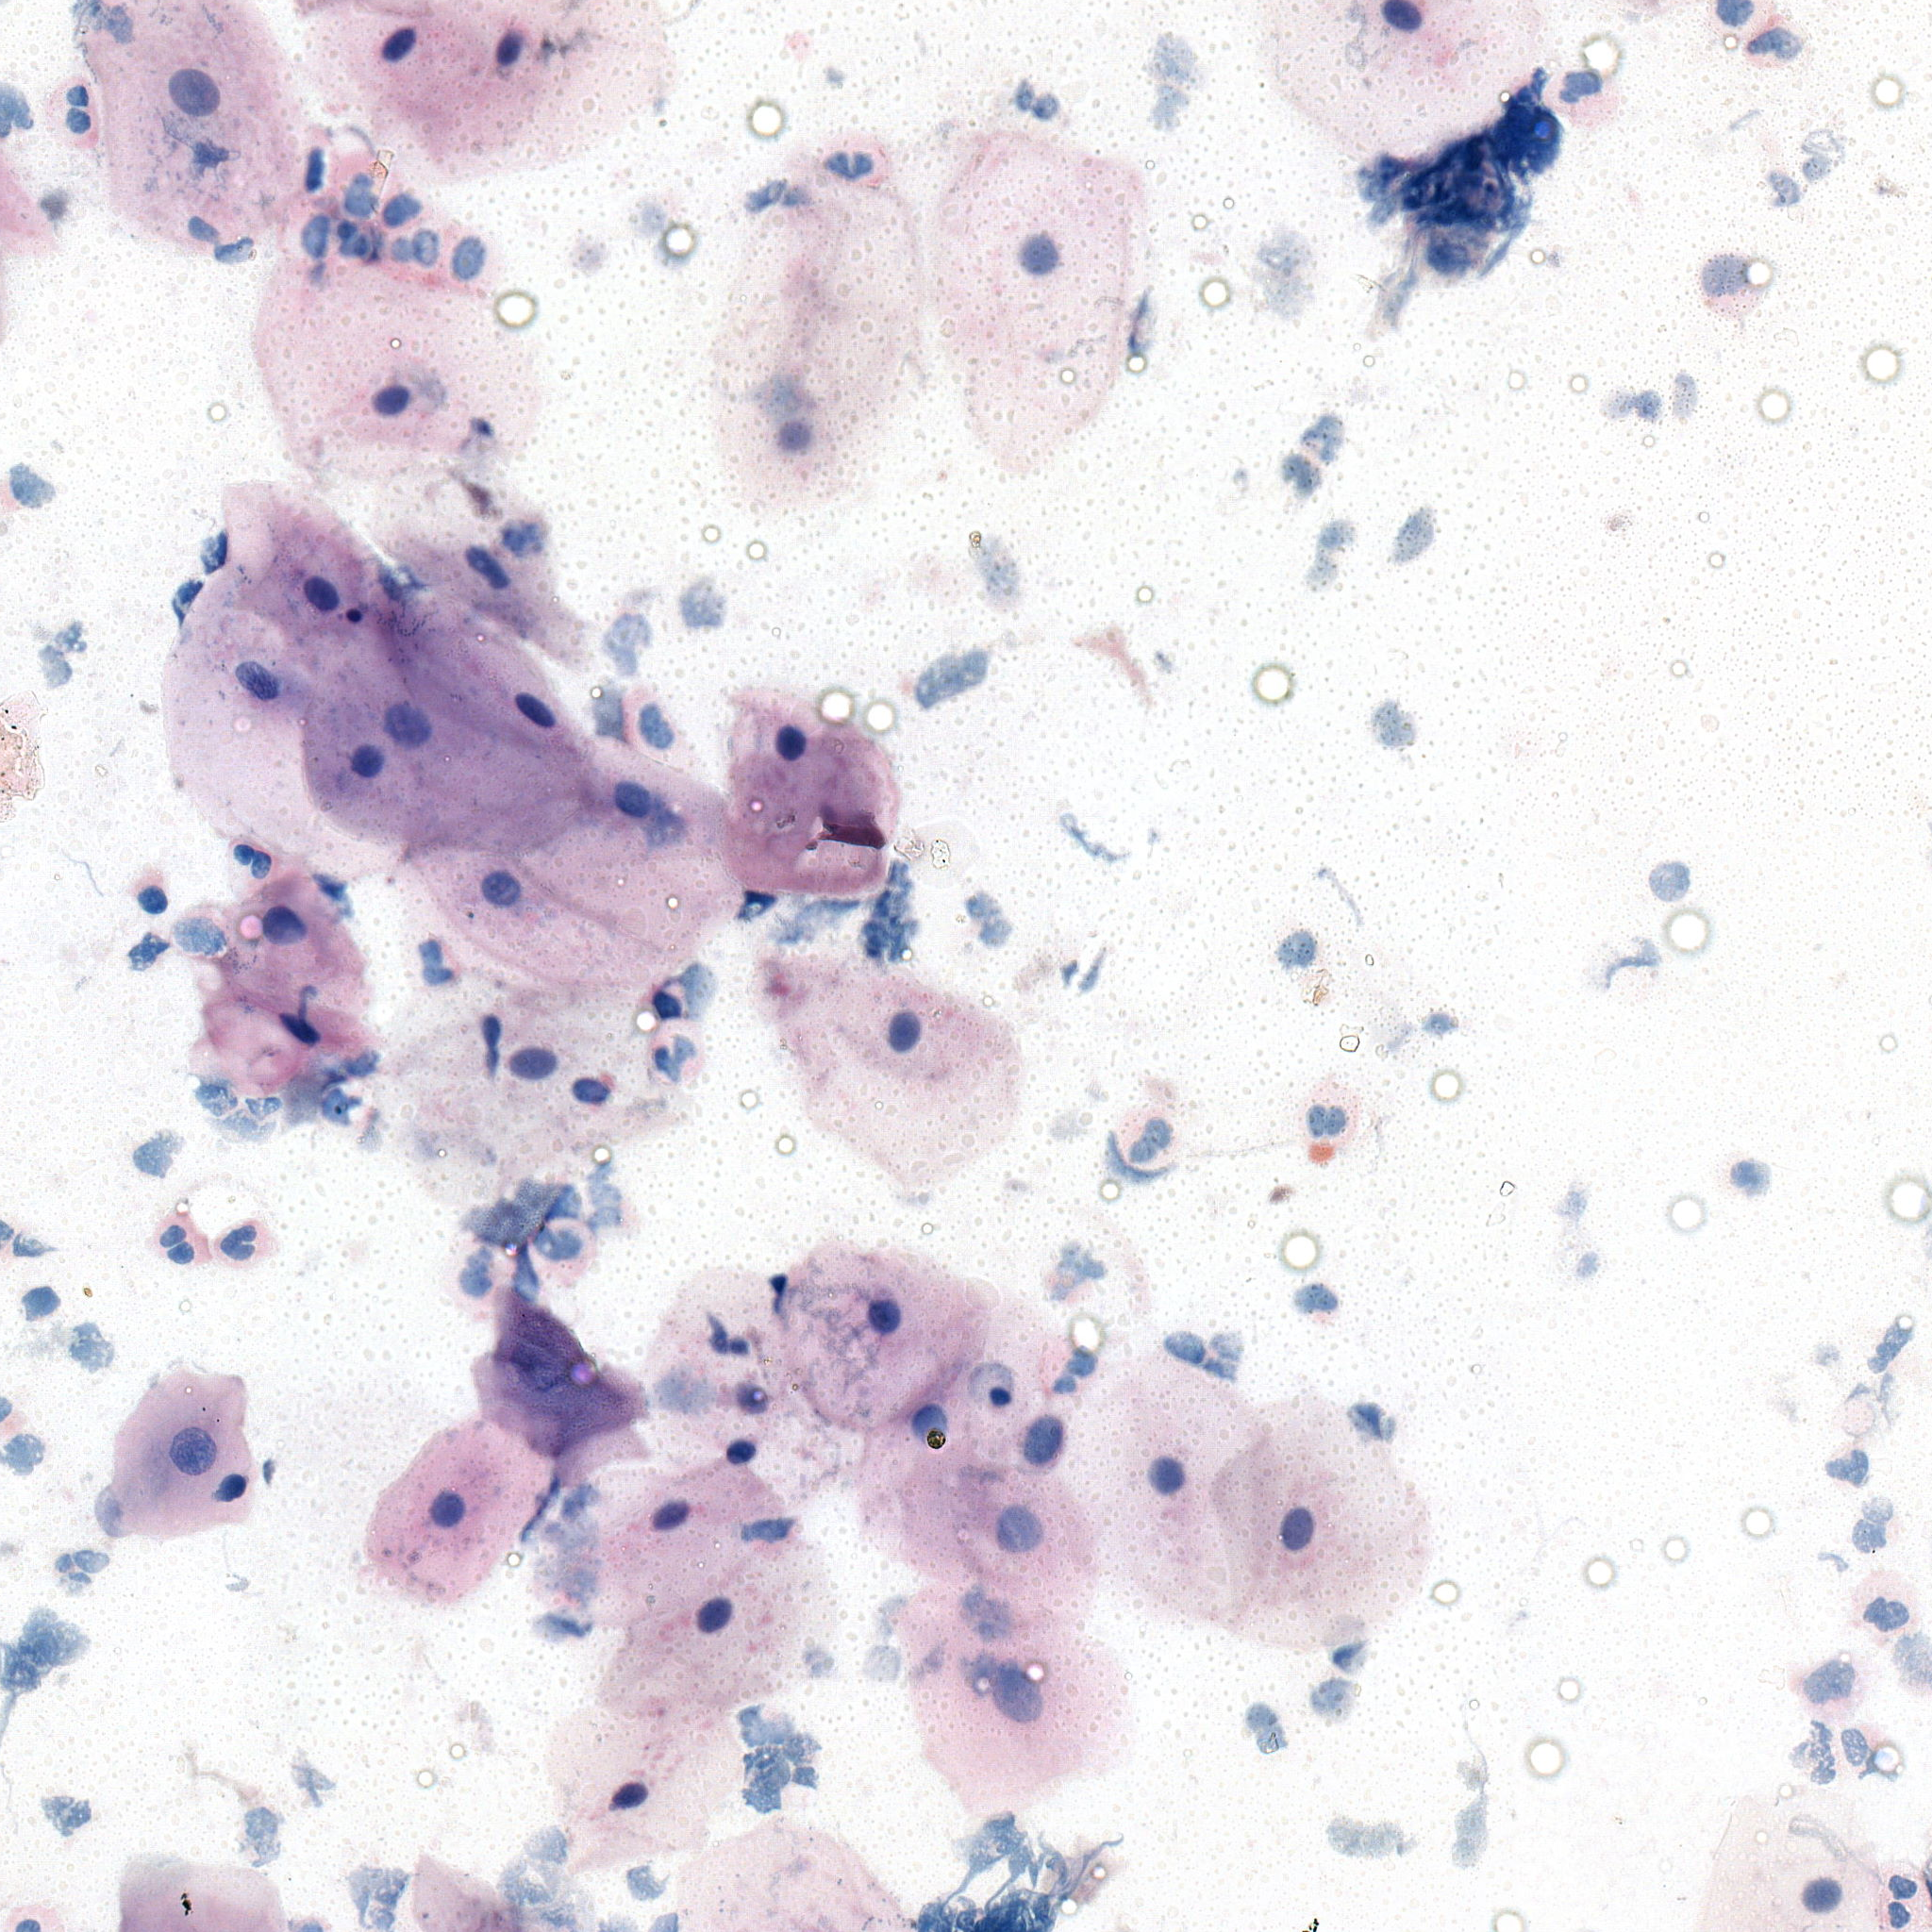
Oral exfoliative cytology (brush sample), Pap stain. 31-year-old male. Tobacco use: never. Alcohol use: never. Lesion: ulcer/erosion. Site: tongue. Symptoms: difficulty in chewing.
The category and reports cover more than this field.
Sample category II or III (scale I to IV): mild changes up to atypical or suspicious cells, not definitely malignant.
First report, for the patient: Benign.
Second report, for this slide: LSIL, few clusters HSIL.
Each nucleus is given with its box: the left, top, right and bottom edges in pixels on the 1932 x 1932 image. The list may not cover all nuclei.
Nuclei: left=1382, top=0, right=1422, bottom=30; left=381, top=27, right=416, bottom=61; left=496, top=30, right=524, bottom=66; left=169, top=69, right=219, bottom=115; left=303, top=216, right=327, bottom=258; left=1021, top=236, right=1060, bottom=273; left=452, top=240, right=485, bottom=278; left=373, top=385, right=409, bottom=414; left=777, top=420, right=811, bottom=451; left=304, top=576, right=339, bottom=610; left=235, top=661, right=279, bottom=700; left=515, top=692, right=556, bottom=726; left=384, top=702, right=431, bottom=746; left=775, top=725, right=806, bottom=759; left=350, top=744, right=384, bottom=777; left=614, top=781, right=652, bottom=817; left=481, top=871, right=520, bottom=906; left=262, top=906, right=306, bottom=944; left=280, top=1013, right=319, bottom=1044; left=888, top=1010, right=921, bottom=1052; left=510, top=1049, right=558, bottom=1079; left=574, top=1079, right=608, bottom=1102; left=868, top=1299, right=900, bottom=1333; left=735, top=1383, right=767, bottom=1411; left=915, top=1405, right=947, bottom=1438; left=1024, top=1416, right=1062, bottom=1464; left=169, top=1427, right=216, bottom=1474; left=726, top=1441, right=755, bottom=1463; left=1148, top=1457, right=1184, bottom=1493; left=429, top=1490, right=465, bottom=1526; left=652, top=1500, right=689, bottom=1529; left=996, top=1505, right=1042, bottom=1552; left=1279, top=1507, right=1314, bottom=1550; left=696, top=1597, right=731, bottom=1632; left=992, top=1663, right=1041, bottom=1722; left=610, top=1782, right=647, bottom=1808